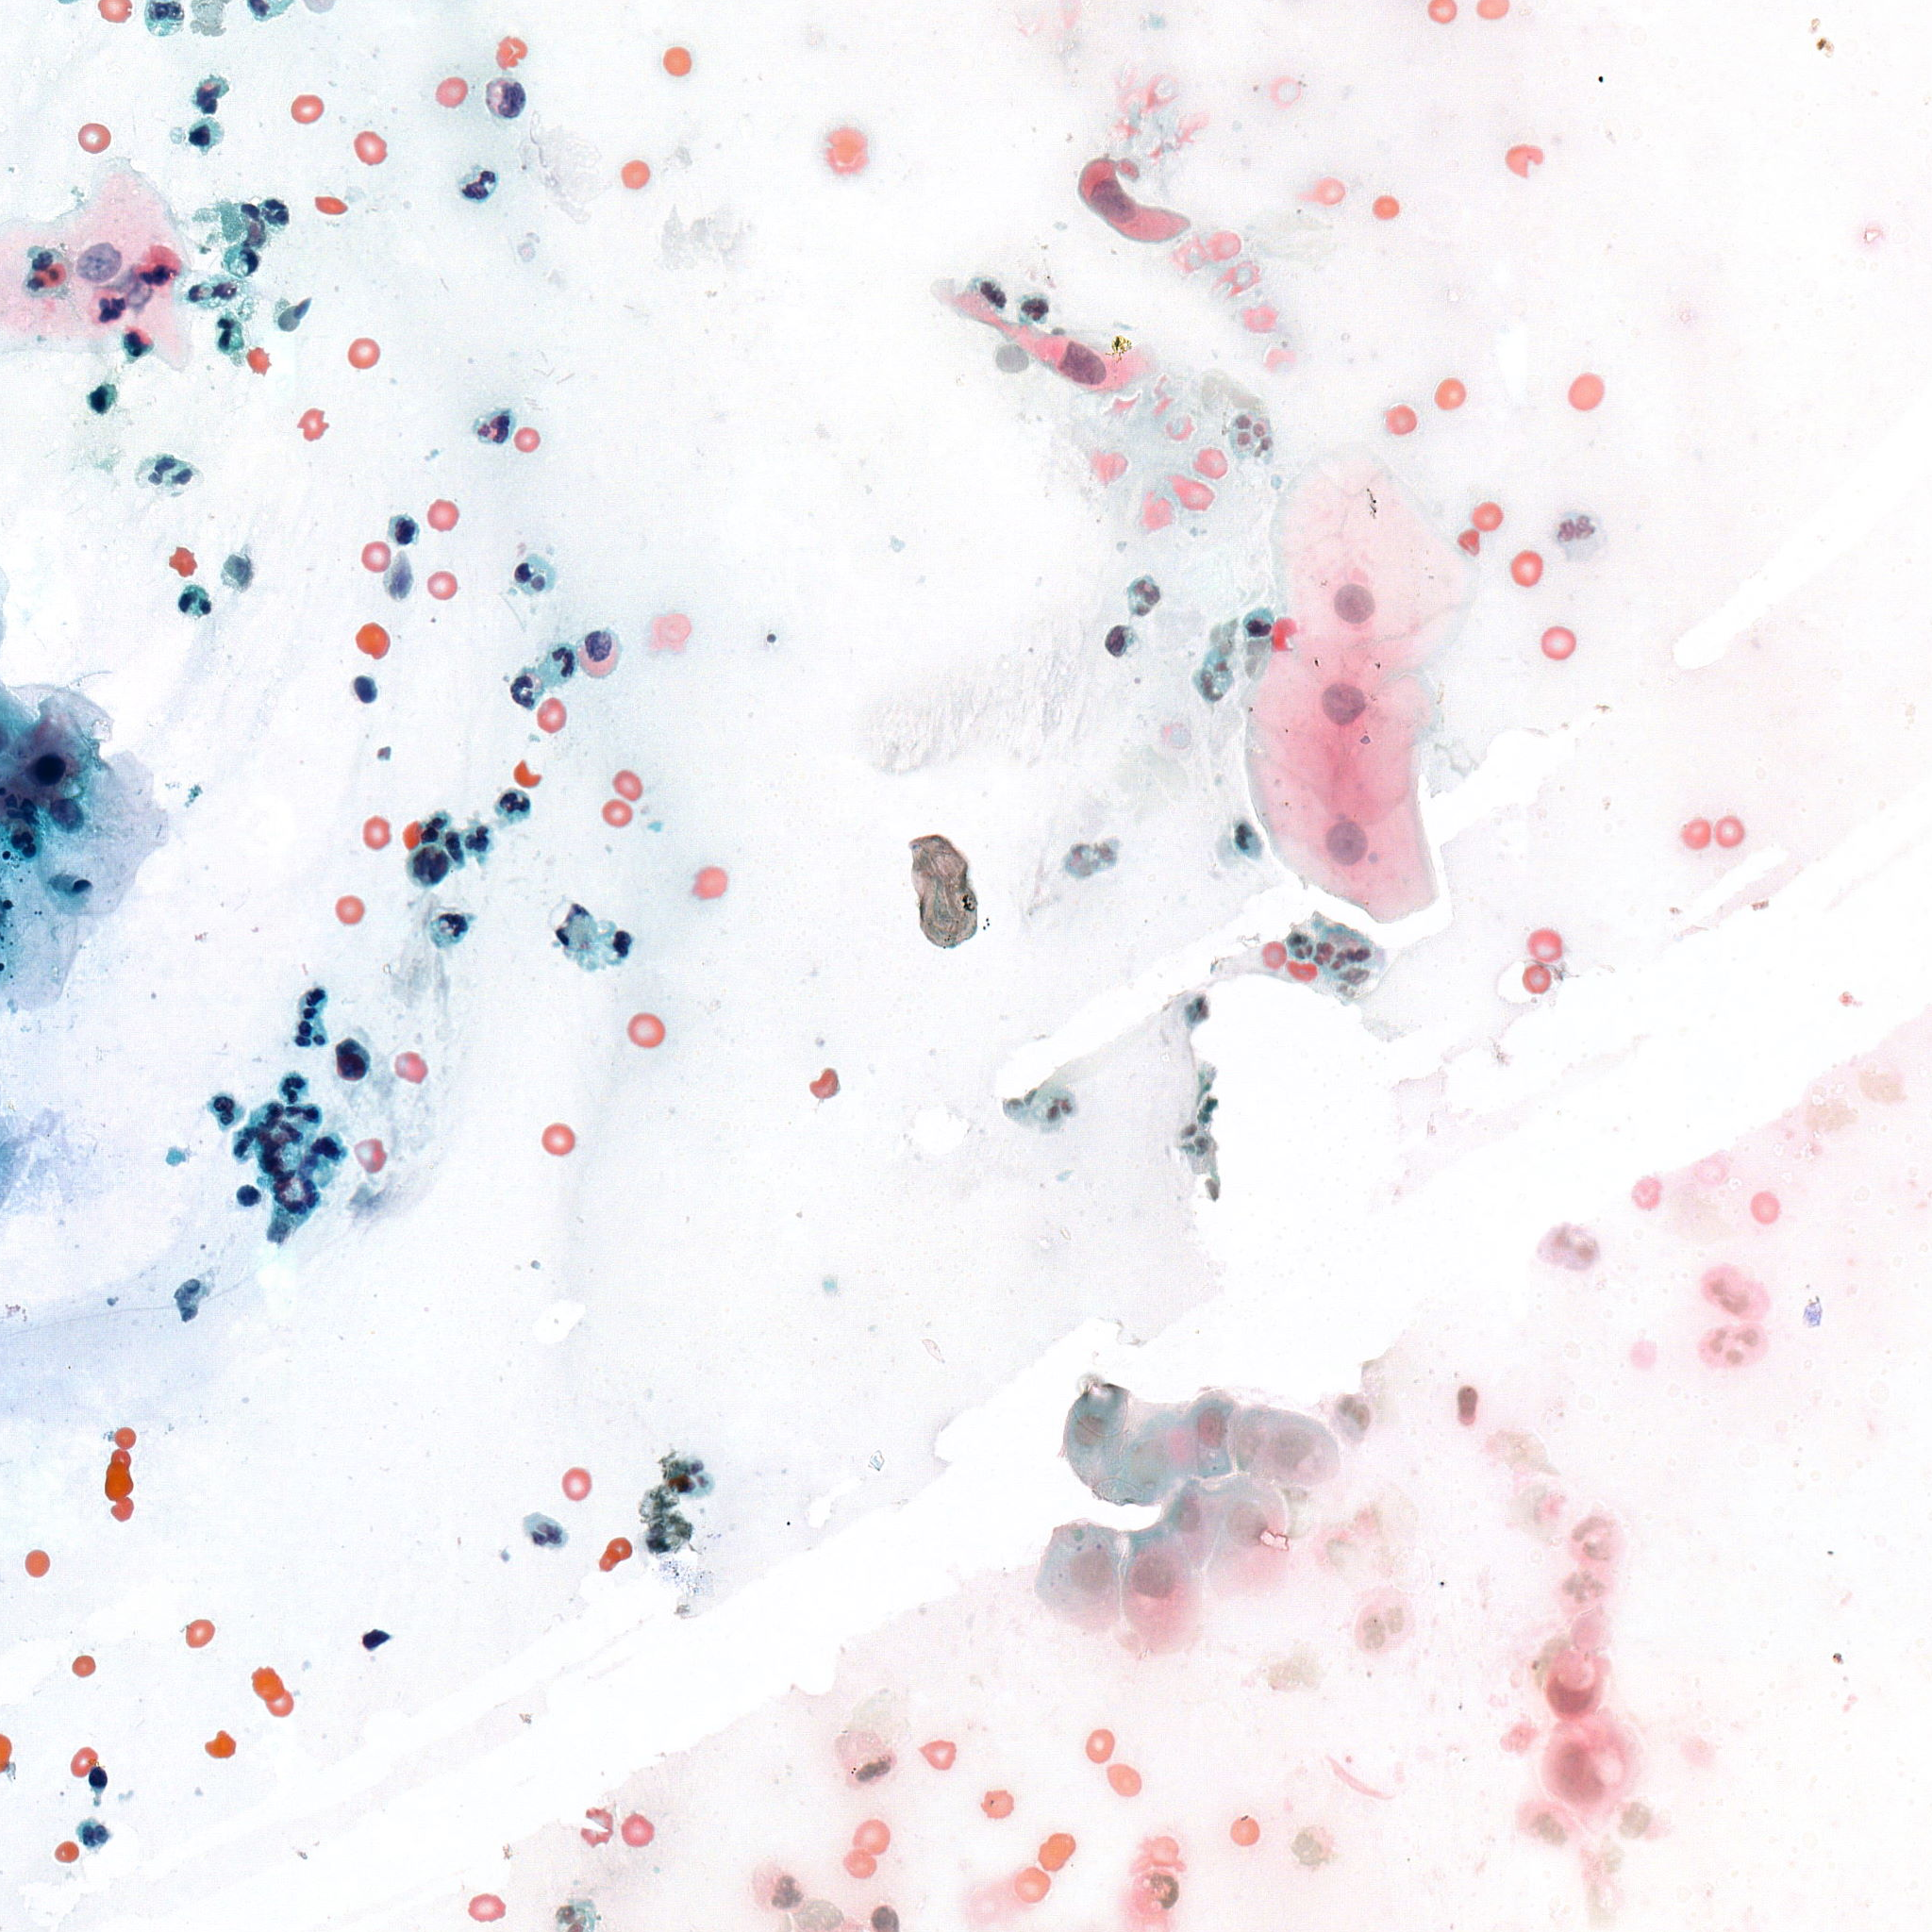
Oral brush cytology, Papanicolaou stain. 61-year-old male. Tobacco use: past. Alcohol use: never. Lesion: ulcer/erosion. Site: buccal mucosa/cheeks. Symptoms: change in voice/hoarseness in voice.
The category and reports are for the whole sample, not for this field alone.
The sample was graded category II or III on a scale from I to IV: mild changes up to atypical or suspicious cells, not definitely malignant.
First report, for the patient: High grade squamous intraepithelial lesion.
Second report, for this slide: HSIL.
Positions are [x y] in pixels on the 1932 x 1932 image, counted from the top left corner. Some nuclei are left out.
Nuclei: [1113 200]; [100 263]; [1083 362]; [1356 604]; [1344 704]; [46 770]; [68 815]; [1348 843]; [1248 1524]; [1155 1581]